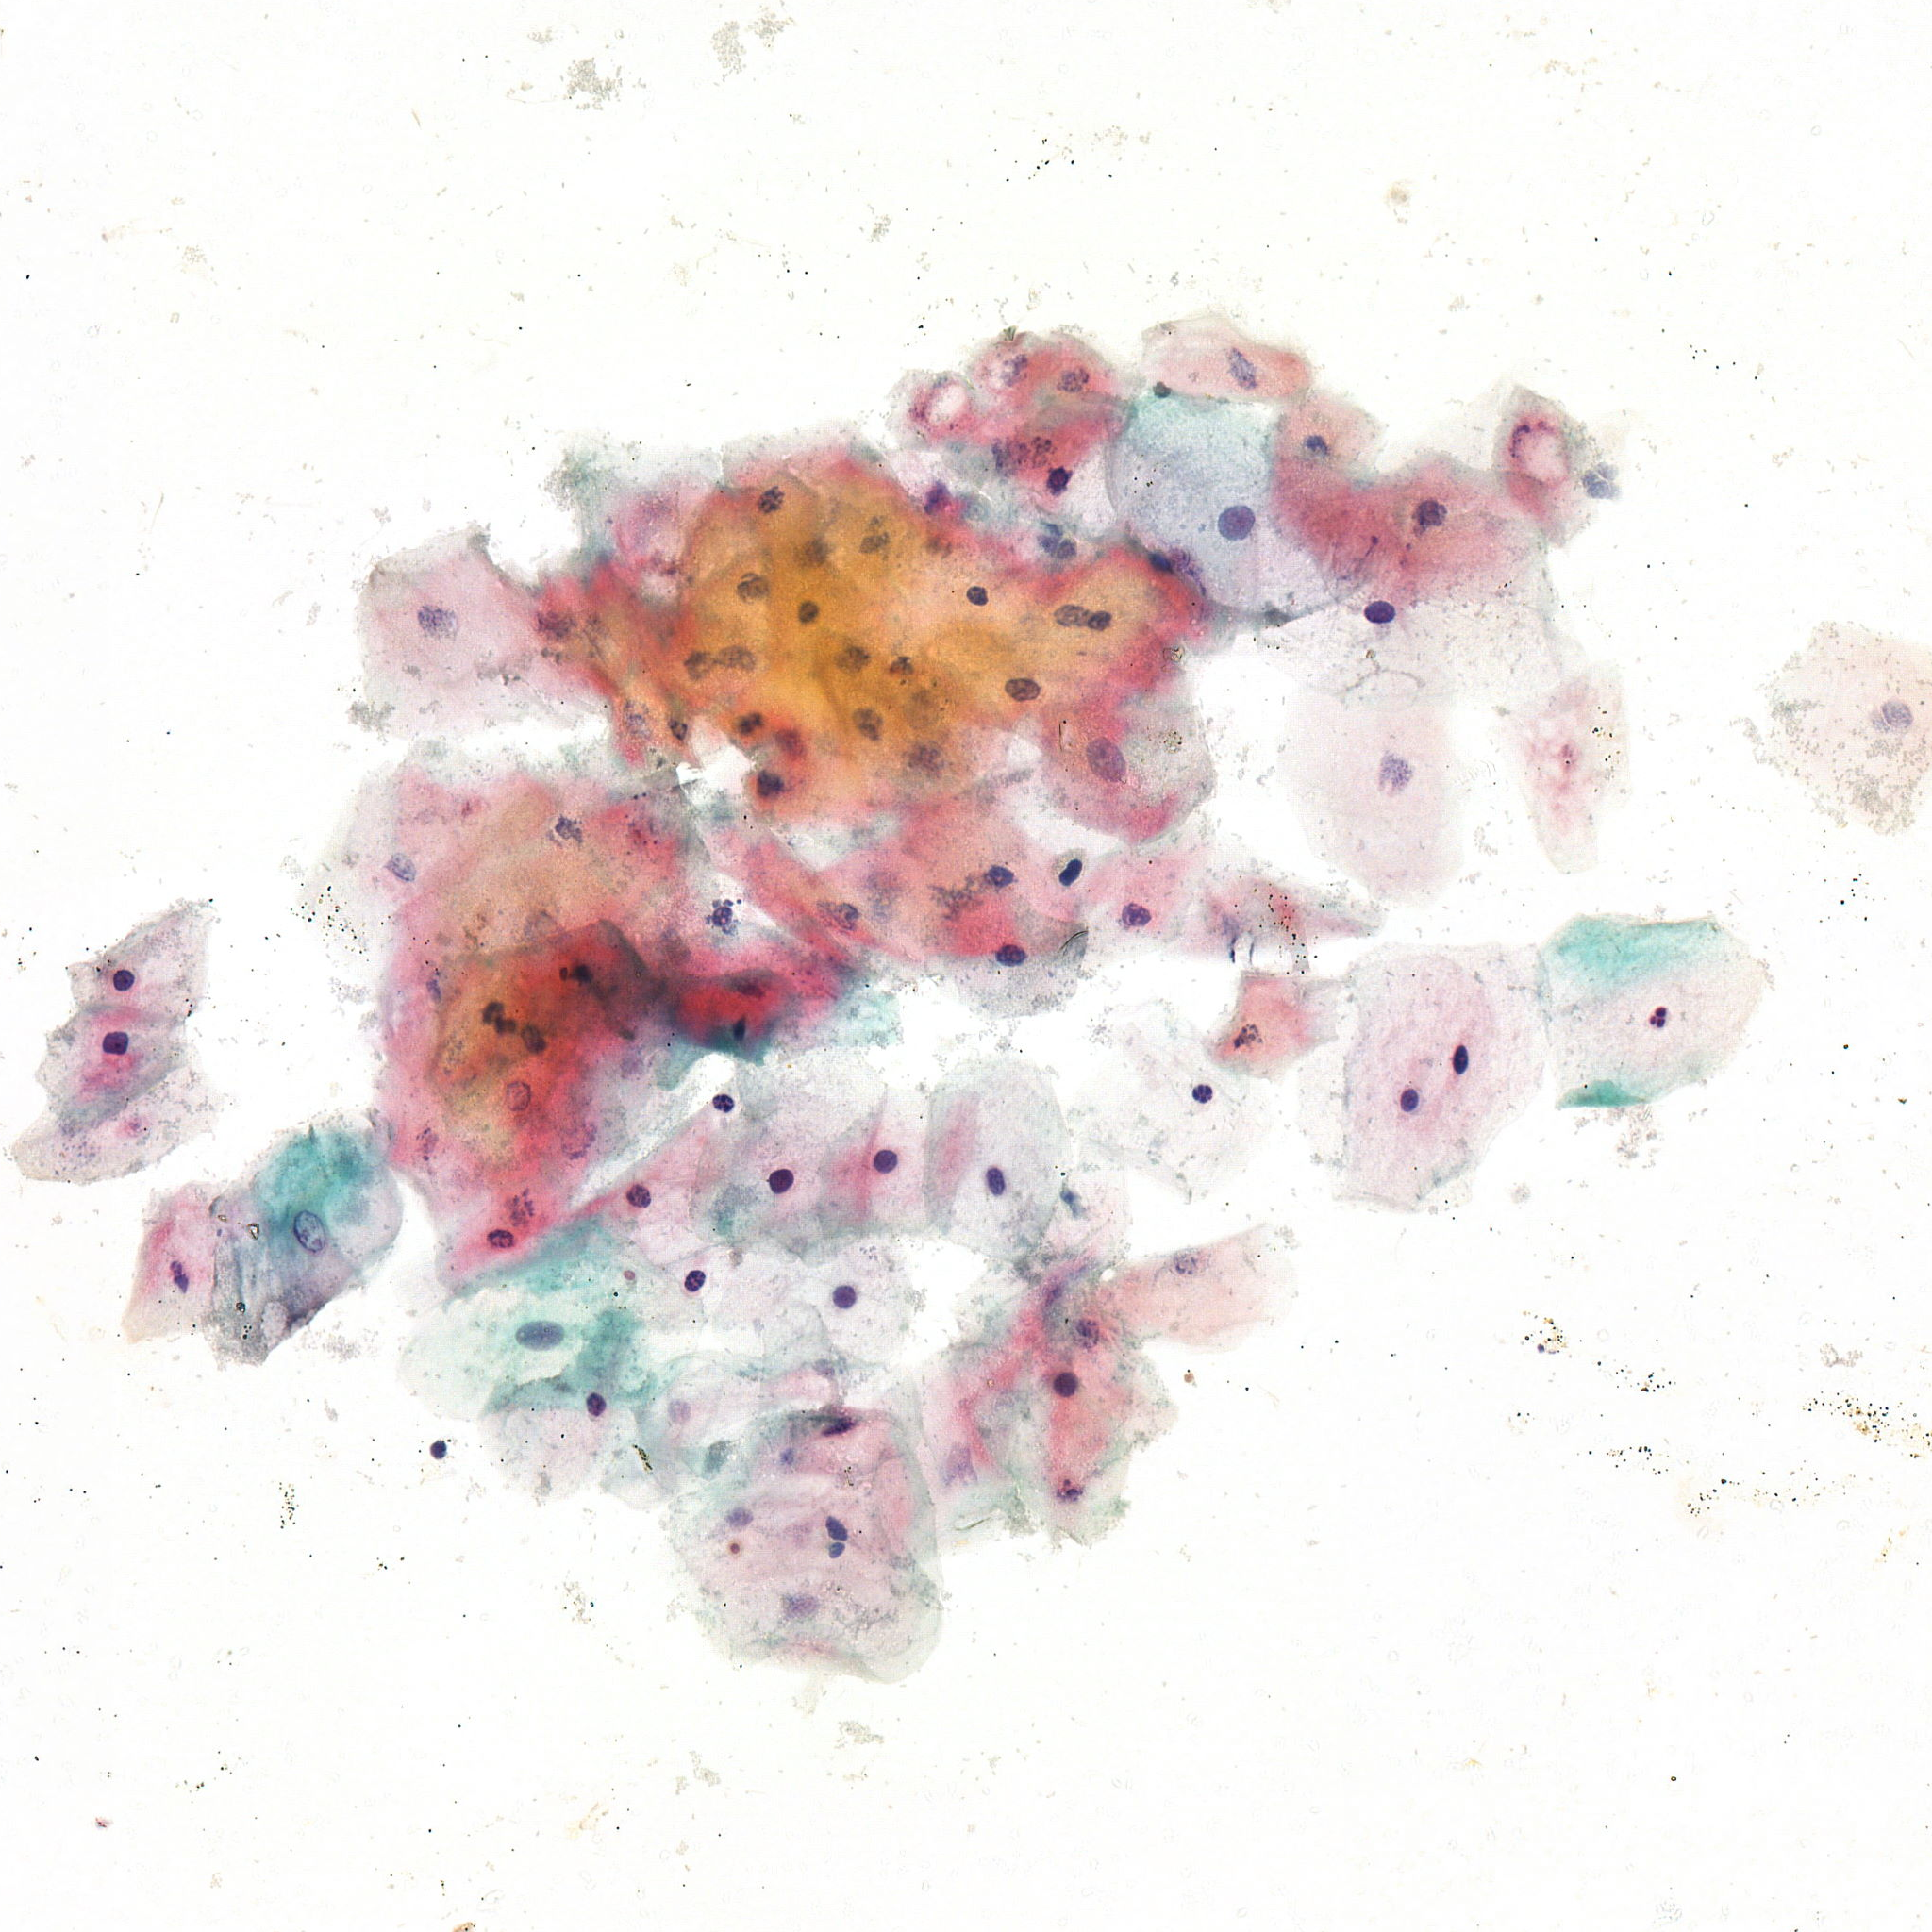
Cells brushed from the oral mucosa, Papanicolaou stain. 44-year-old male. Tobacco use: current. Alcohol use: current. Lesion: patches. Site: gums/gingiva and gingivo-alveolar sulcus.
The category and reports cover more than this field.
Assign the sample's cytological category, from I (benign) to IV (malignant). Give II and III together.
Category I: benign squamous cells without atypia.
First report, for the patient: Absence of atypical or abnormal cells.
Second report, for this slide: Normal.
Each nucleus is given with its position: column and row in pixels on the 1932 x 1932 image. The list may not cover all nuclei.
Nuclei: column 1242, row 369; column 1073, row 380; column 1317, row 445; column 1060, row 481; column 940, row 499; column 1432, row 512; column 1236, row 523; column 874, row 543; column 812, row 555; column 977, row 595; column 808, row 612; column 1379, row 612; column 1070, row 615; column 1099, row 621; column 438, row 622; column 736, row 658; column 853, row 660; column 1022, row 690; column 867, row 724; column 749, row 725; column 792, row 744; column 1106, row 760; column 925, row 763; column 770, row 783; column 569, row 828; column 1000, row 876; column 1135, row 915; column 1011, row 956; column 581, row 973; column 124, row 980; column 493, row 1012; column 1247, row 1037; column 533, row 1039; column 115, row 1043; column 1460, row 1059; column 1202, row 1094; column 1410, row 1100; column 723, row 1103; column 886, row 1161; column 996, row 1182; column 781, row 1182; column 639, row 1197; column 310, row 1232; column 501, row 1239; column 179, row 1277; column 695, row 1281; column 845, row 1297; column 540, row 1336; column 1066, row 1385; column 596, row 1404; column 836, row 1529; column 836, row 1550